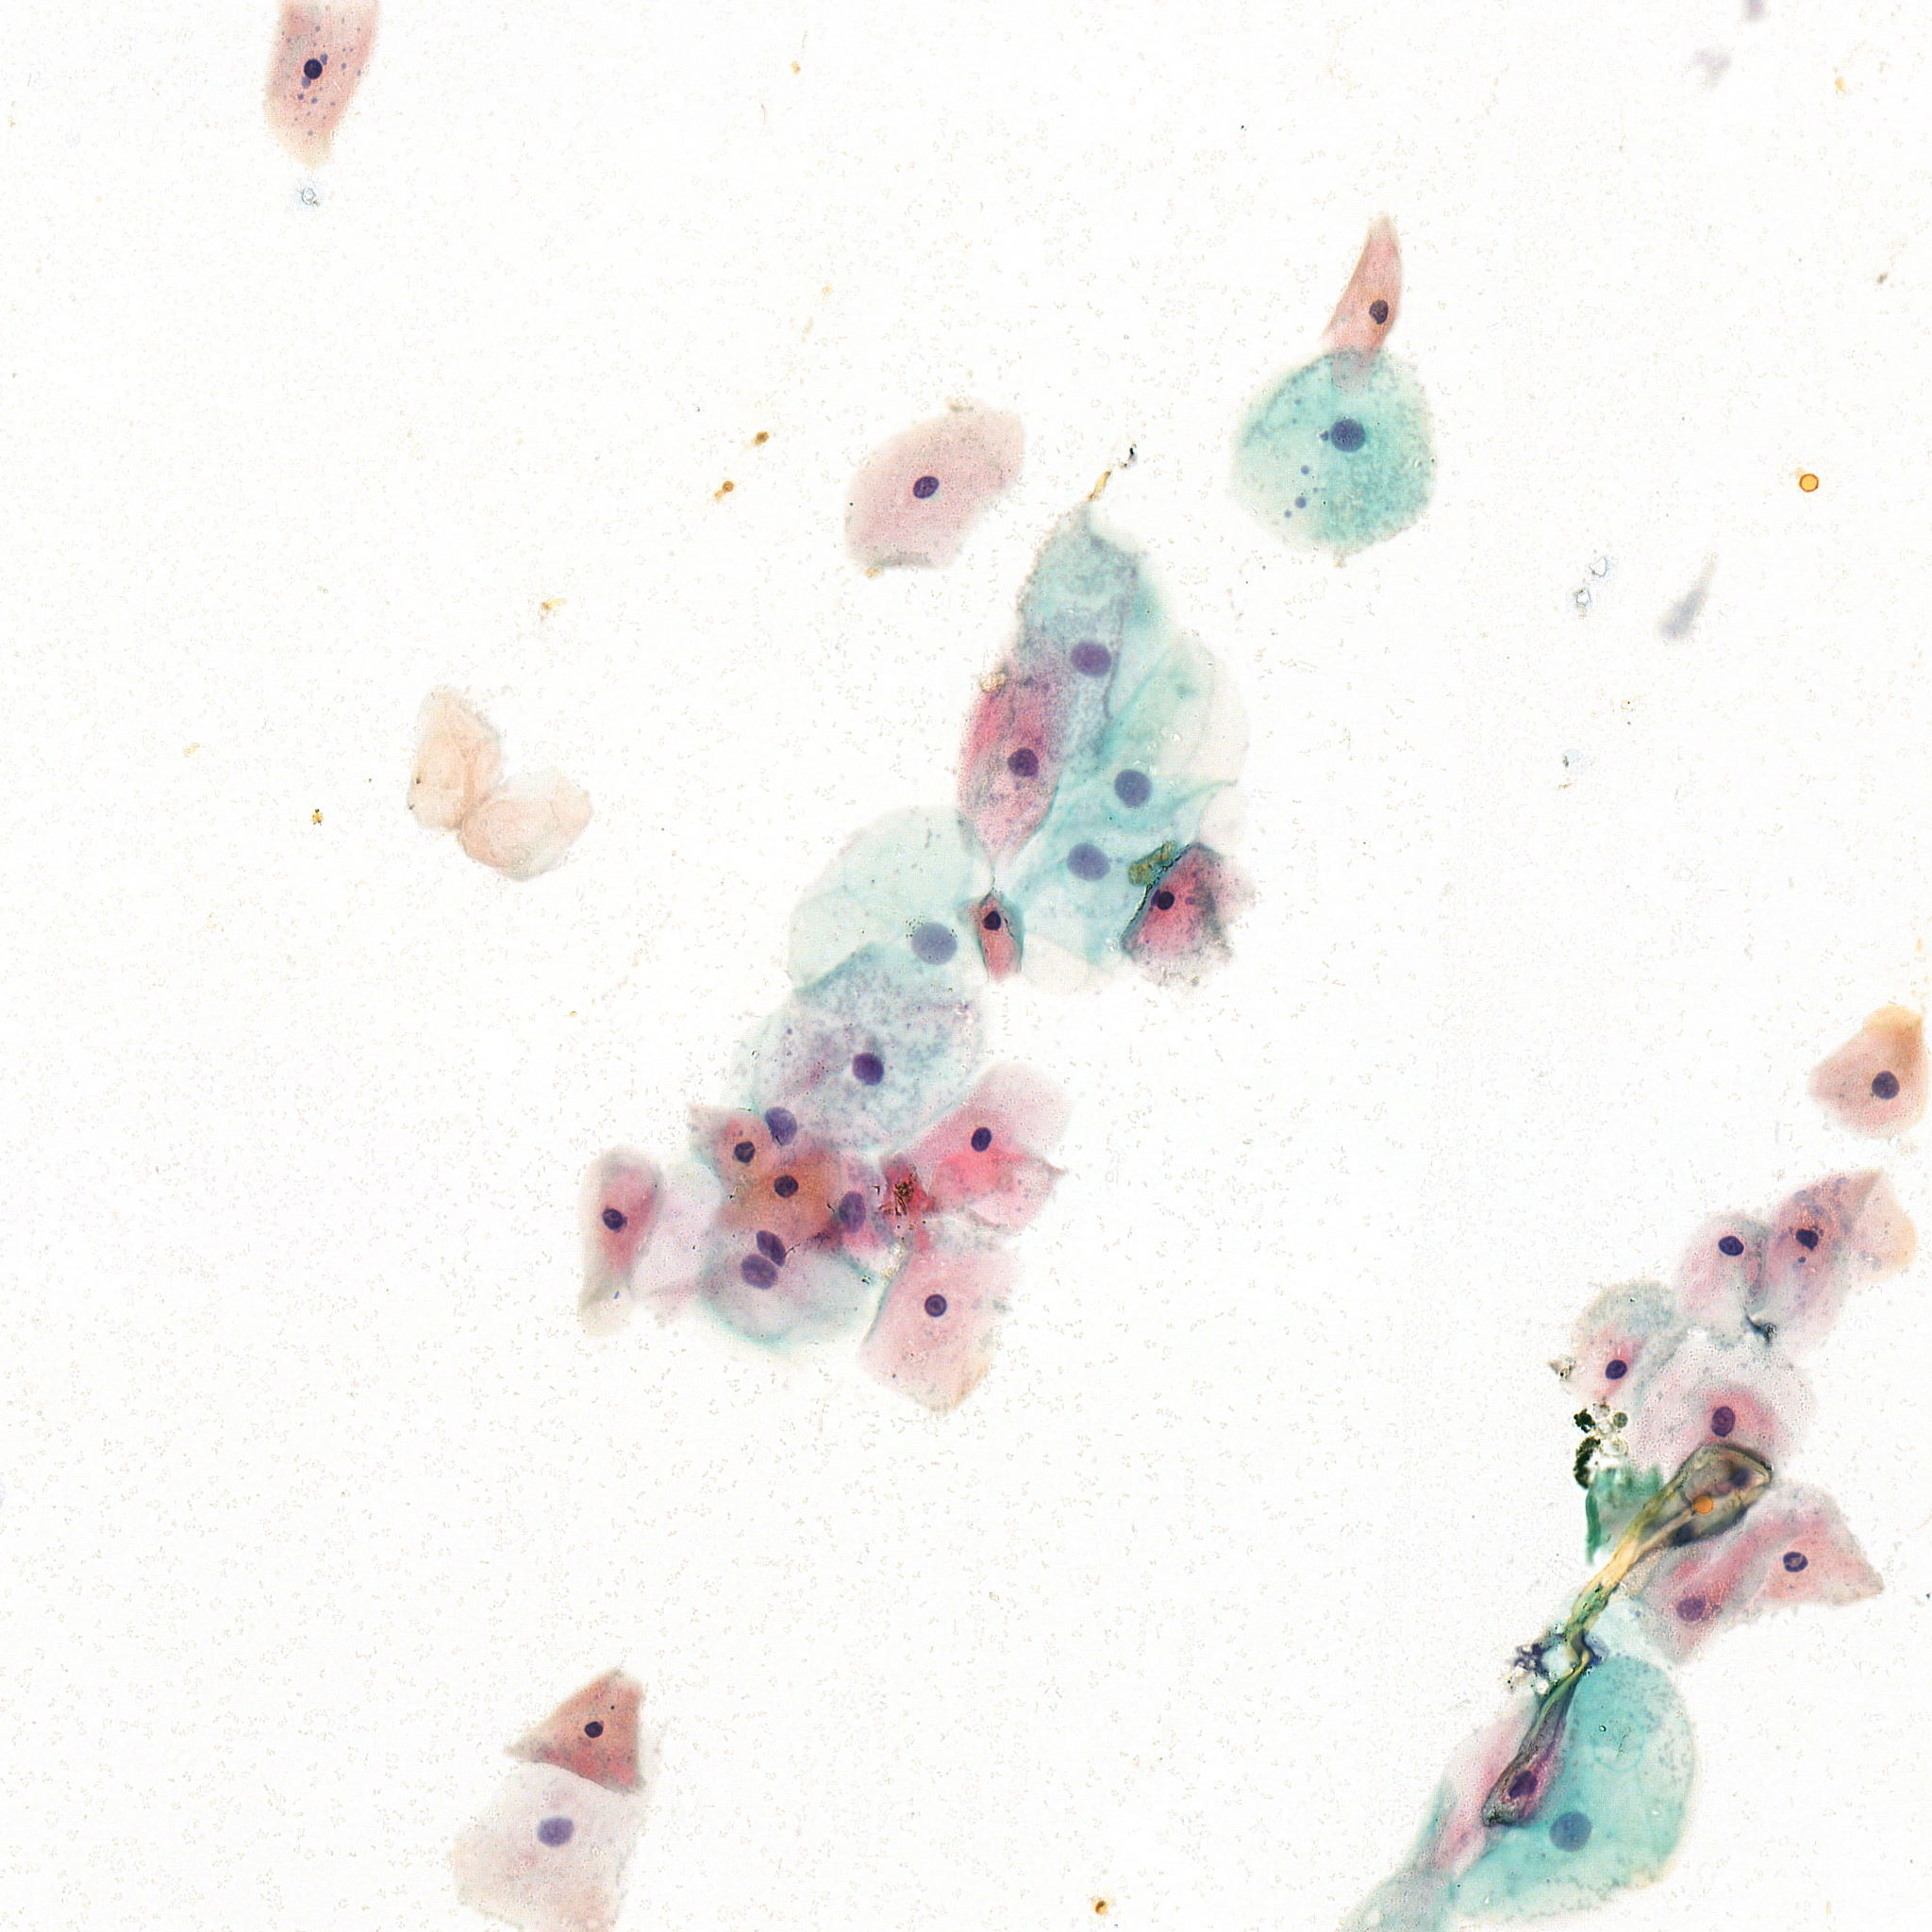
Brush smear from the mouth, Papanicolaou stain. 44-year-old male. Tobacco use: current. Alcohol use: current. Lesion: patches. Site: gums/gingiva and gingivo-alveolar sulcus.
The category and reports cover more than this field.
Sample category I (scale I to IV): normal or benign squamous epithelial cells, no cytological atypia.
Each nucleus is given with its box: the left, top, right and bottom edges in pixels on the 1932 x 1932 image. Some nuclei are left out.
Nuclei: left=304, top=58, right=323, bottom=79; left=1368, top=298, right=1389, bottom=325; left=1330, top=419, right=1366, bottom=453; left=912, top=476, right=939, bottom=499; left=1071, top=642, right=1111, bottom=678; left=1008, top=747, right=1038, bottom=777; left=1114, top=769, right=1151, bottom=806; left=1066, top=842, right=1110, bottom=881; left=1152, top=891, right=1174, bottom=909; left=910, top=922, right=958, bottom=964; left=851, top=1052, right=885, bottom=1086; left=1872, top=1070, right=1900, bottom=1099; left=764, top=1106, right=798, bottom=1147; left=972, top=1127, right=991, bottom=1152; left=734, top=1141, right=756, bottom=1164; left=774, top=1175, right=798, bottom=1198; left=838, top=1191, right=866, bottom=1235; left=603, top=1207, right=625, bottom=1230; left=1795, top=1229, right=1819, bottom=1250; left=1718, top=1236, right=1743, bottom=1257; left=756, top=1231, right=787, bottom=1266; left=741, top=1255, right=779, bottom=1290; left=924, top=1293, right=947, bottom=1317; left=1605, top=1358, right=1626, bottom=1379; left=1710, top=1406, right=1735, bottom=1437; left=1730, top=1469, right=1749, bottom=1488; left=1782, top=1552, right=1808, bottom=1573; left=1676, top=1597, right=1705, bottom=1622; left=584, top=1721, right=604, bottom=1739; left=1509, top=1770, right=1540, bottom=1798; left=1549, top=1810, right=1592, bottom=1851; left=537, top=1817, right=575, bottom=1846
Original report on the patient: Absence of atypical or abnormal cells.
Later read of this slide: Normal.